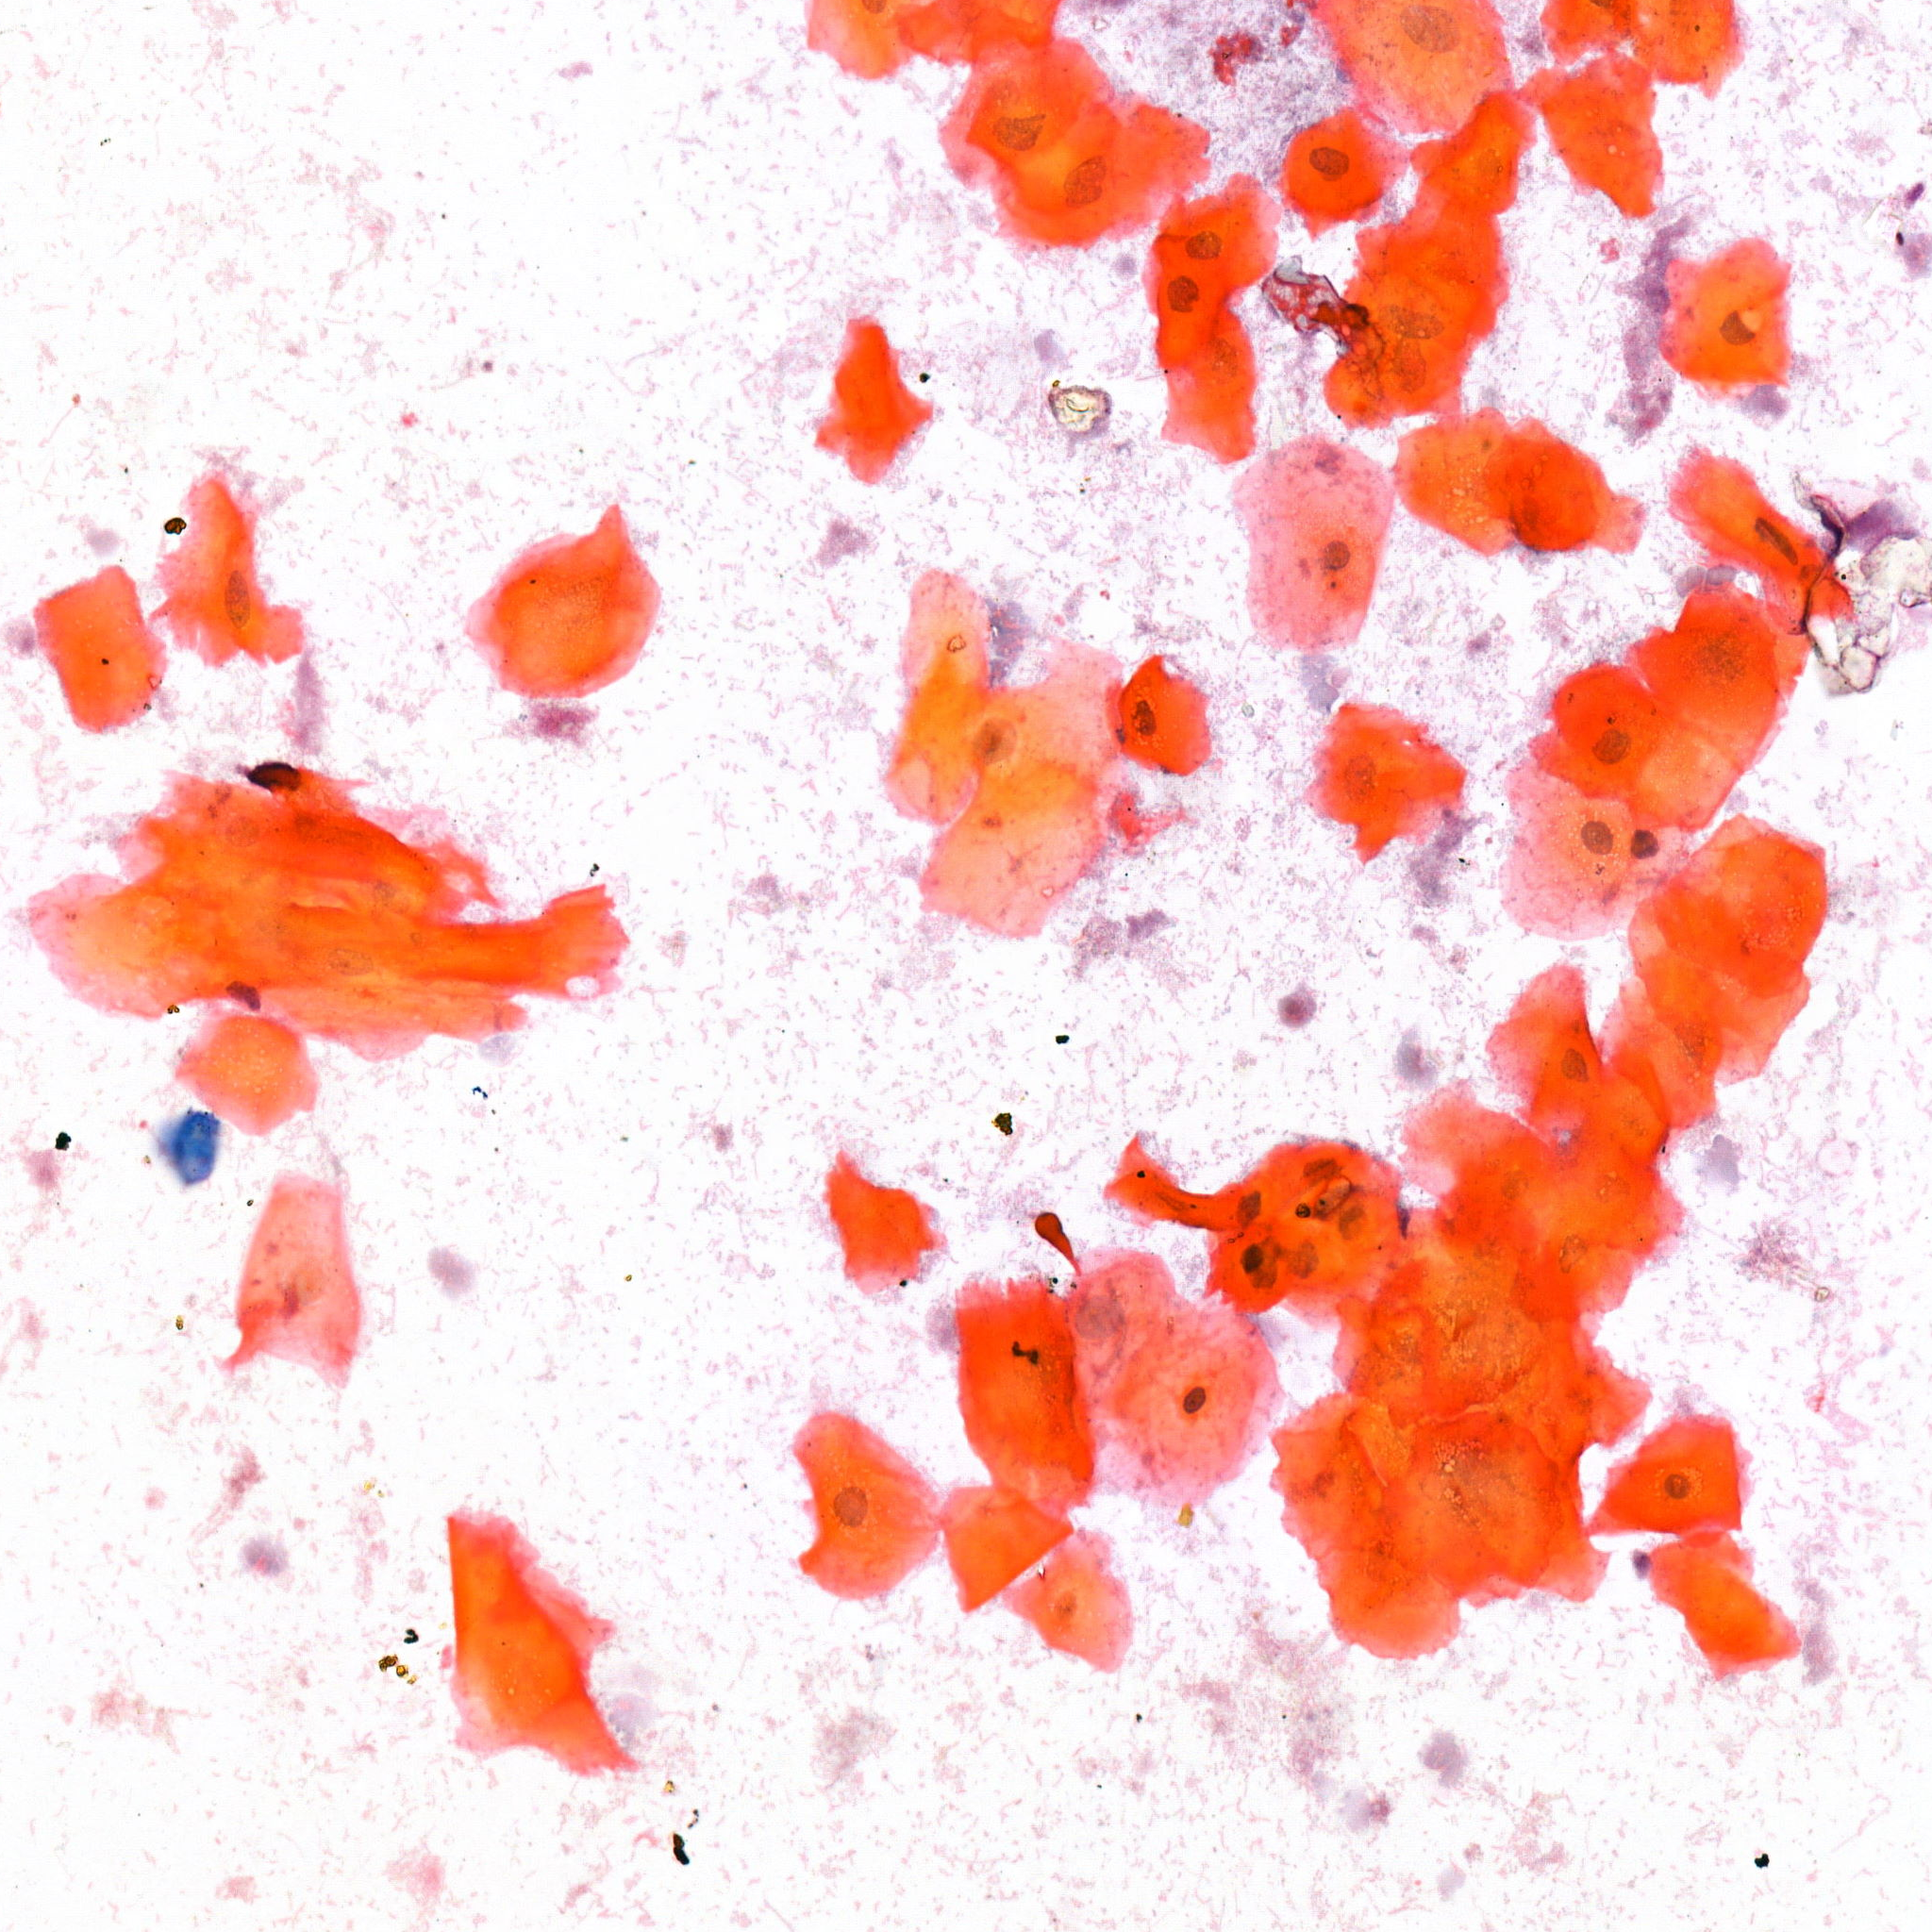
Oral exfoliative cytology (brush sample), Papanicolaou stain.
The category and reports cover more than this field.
Cytological category of the sample: I of IV, benign squamous cells without atypia.
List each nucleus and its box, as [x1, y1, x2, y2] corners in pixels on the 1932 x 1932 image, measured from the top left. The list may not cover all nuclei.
Nuclei: [1401, 3, 1461, 51]; [995, 115, 1041, 152]; [1310, 148, 1350, 173]; [1065, 158, 1104, 204]; [1184, 233, 1222, 257]; [1168, 277, 1198, 314]; [1379, 306, 1442, 339]; [1721, 312, 1755, 344]; [1315, 447, 1345, 473]; [1524, 496, 1540, 528]; [1756, 518, 1797, 563]; [1325, 541, 1352, 569]; [225, 572, 252, 627]; [1136, 701, 1156, 735]; [974, 720, 1018, 764]; [1595, 731, 1632, 762]; [1579, 821, 1613, 857]; [1628, 830, 1659, 860]; [331, 949, 372, 974]; [227, 981, 262, 1011]; [1561, 1048, 1588, 1081]; [1503, 1172, 1526, 1197]; [1234, 1192, 1263, 1226]; [1242, 1247, 1262, 1271]; [1183, 1390, 1205, 1413]; [1664, 1474, 1689, 1499]; [836, 1487, 867, 1526]
Original report on the patient: Focal dense lymphocytic infiltrate with fibrosis.
Later read of this slide: Normal, cluster.